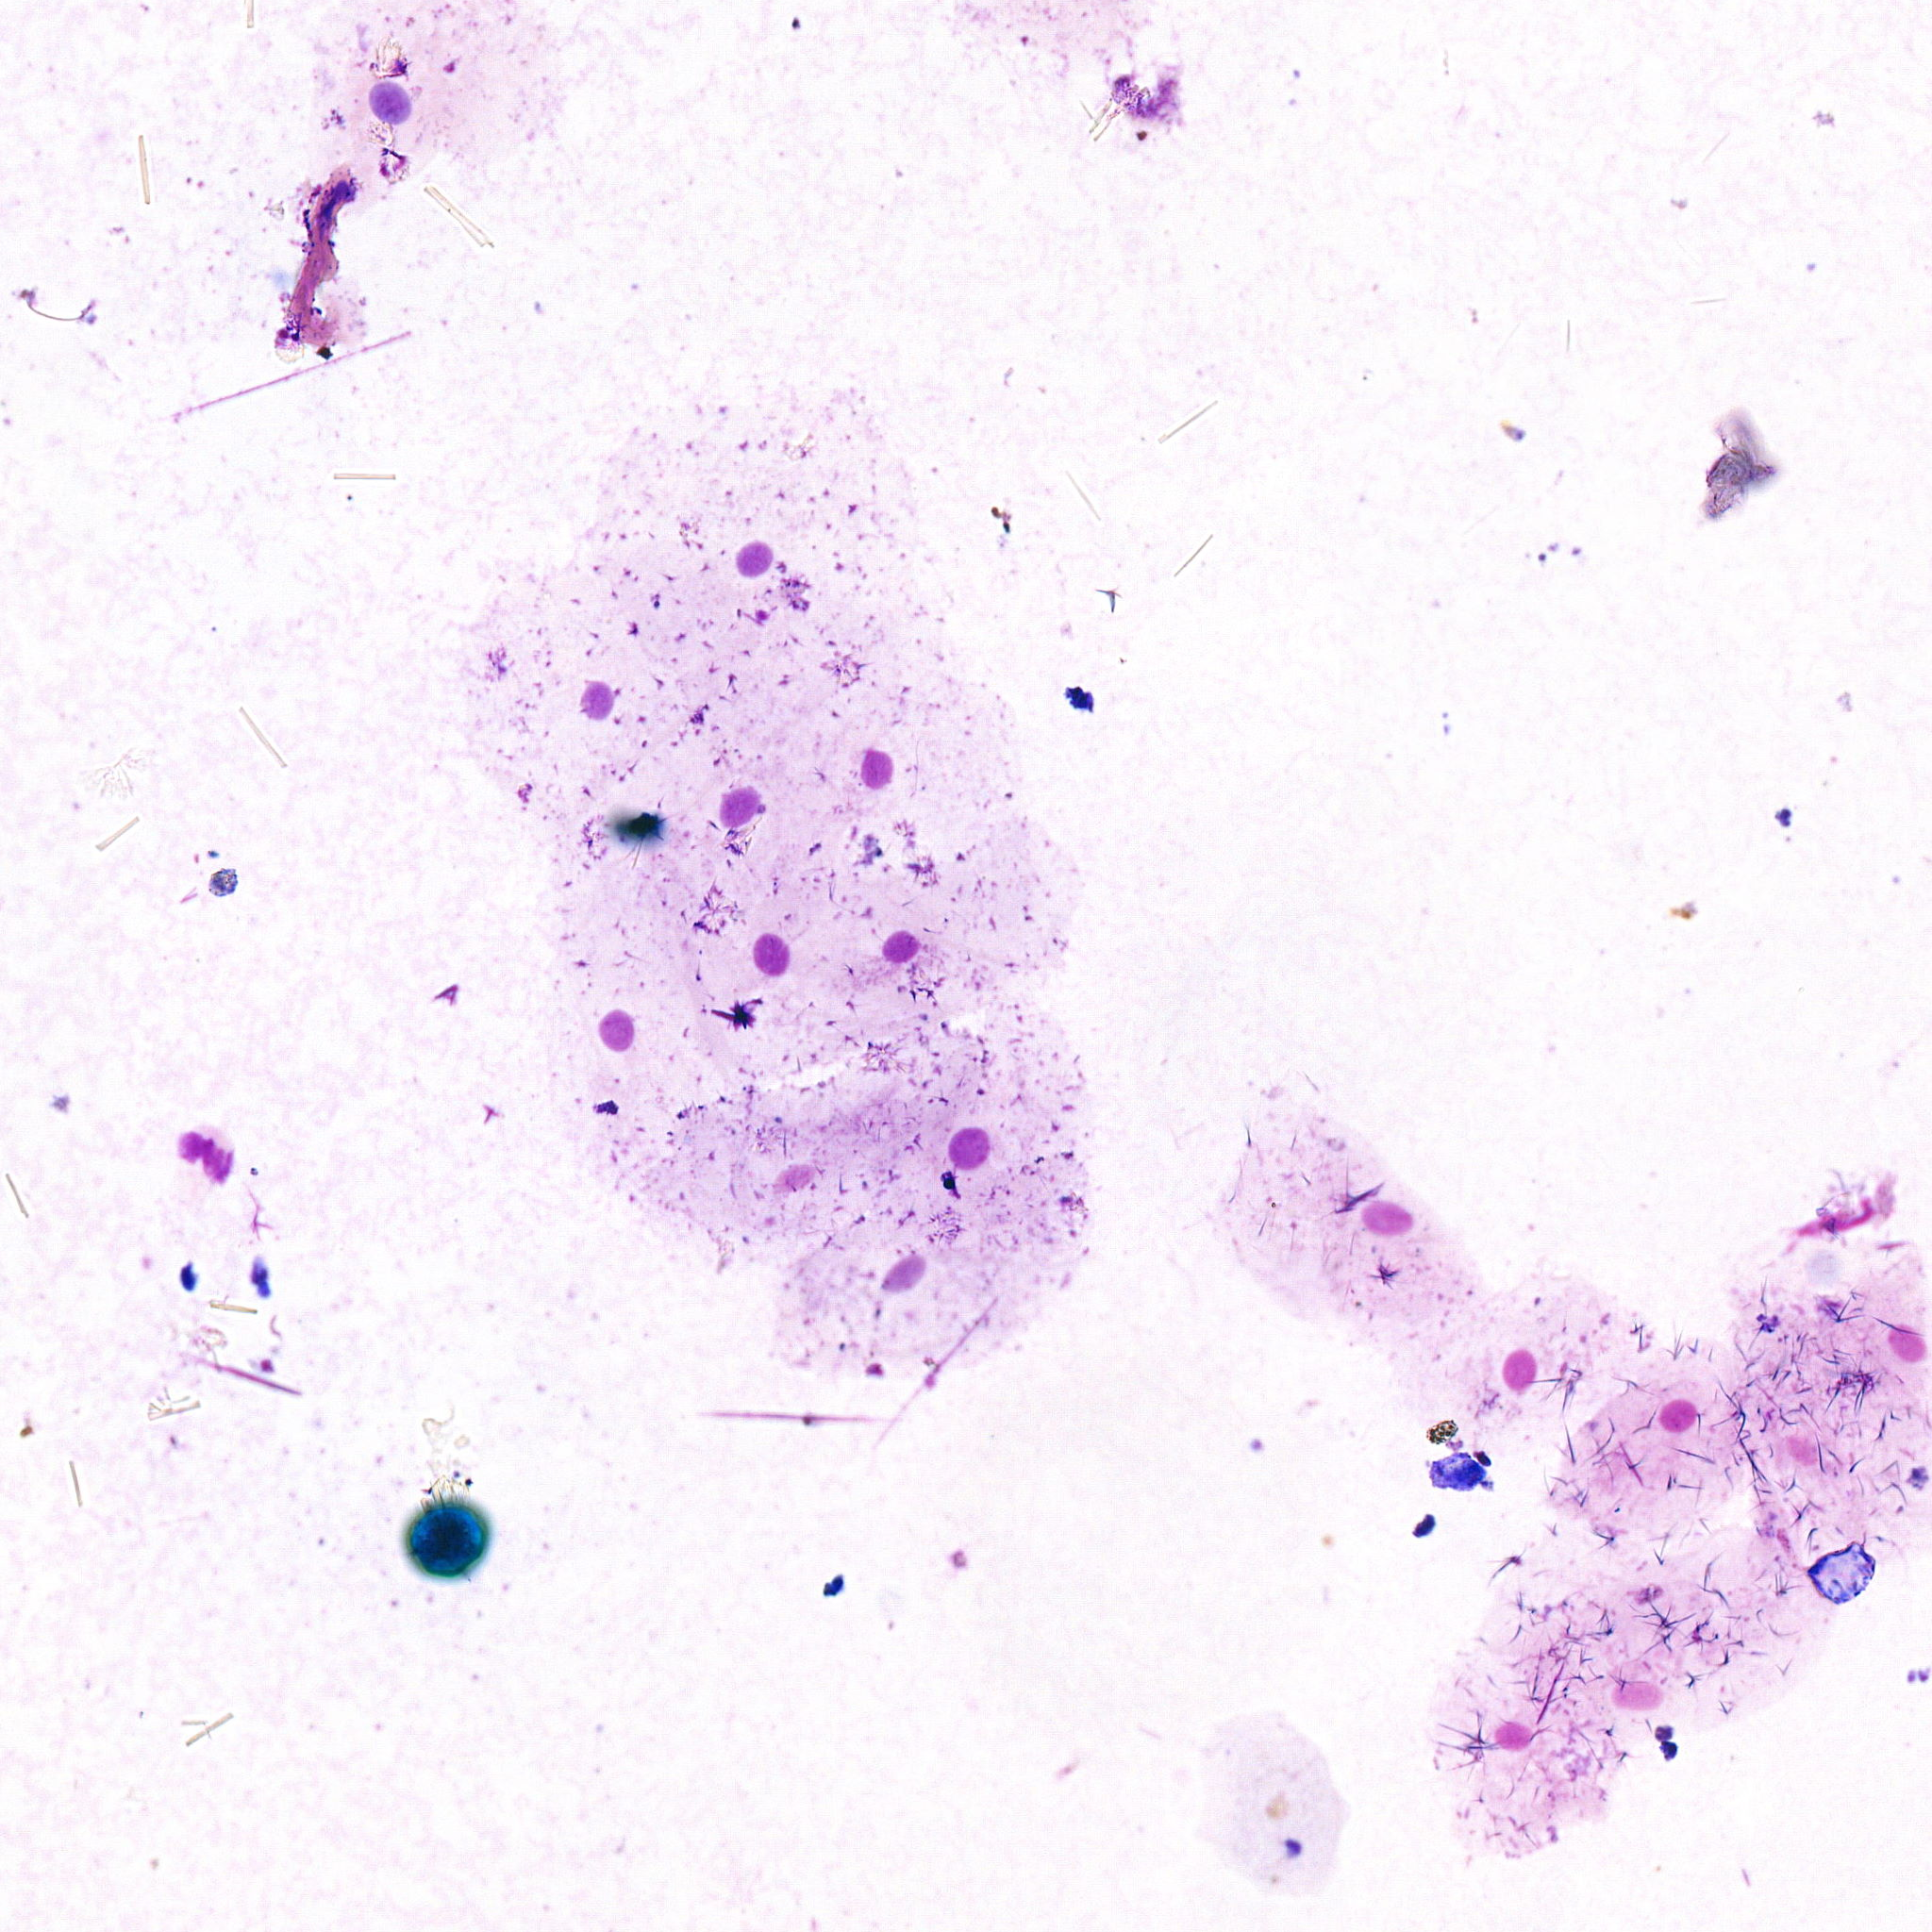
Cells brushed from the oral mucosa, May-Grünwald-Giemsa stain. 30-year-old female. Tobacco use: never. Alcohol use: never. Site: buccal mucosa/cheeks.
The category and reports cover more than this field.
The sample was graded category I on a scale from I to IV: normal or benign squamous epithelial cells, no cytological atypia.
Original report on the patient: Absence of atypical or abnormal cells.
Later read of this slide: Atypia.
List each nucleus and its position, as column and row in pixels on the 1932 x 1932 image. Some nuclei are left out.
Nuclei: column 390, row 104; column 755, row 561; column 598, row 701; column 878, row 771; column 741, row 808; column 901, row 948; column 773, row 956; column 616, row 1031; column 970, row 1150; column 796, row 1178; column 1387, row 1219; column 904, row 1273; column 1907, row 1343; column 1520, row 1371; column 1679, row 1416; column 1636, row 1696; column 1513, row 1737